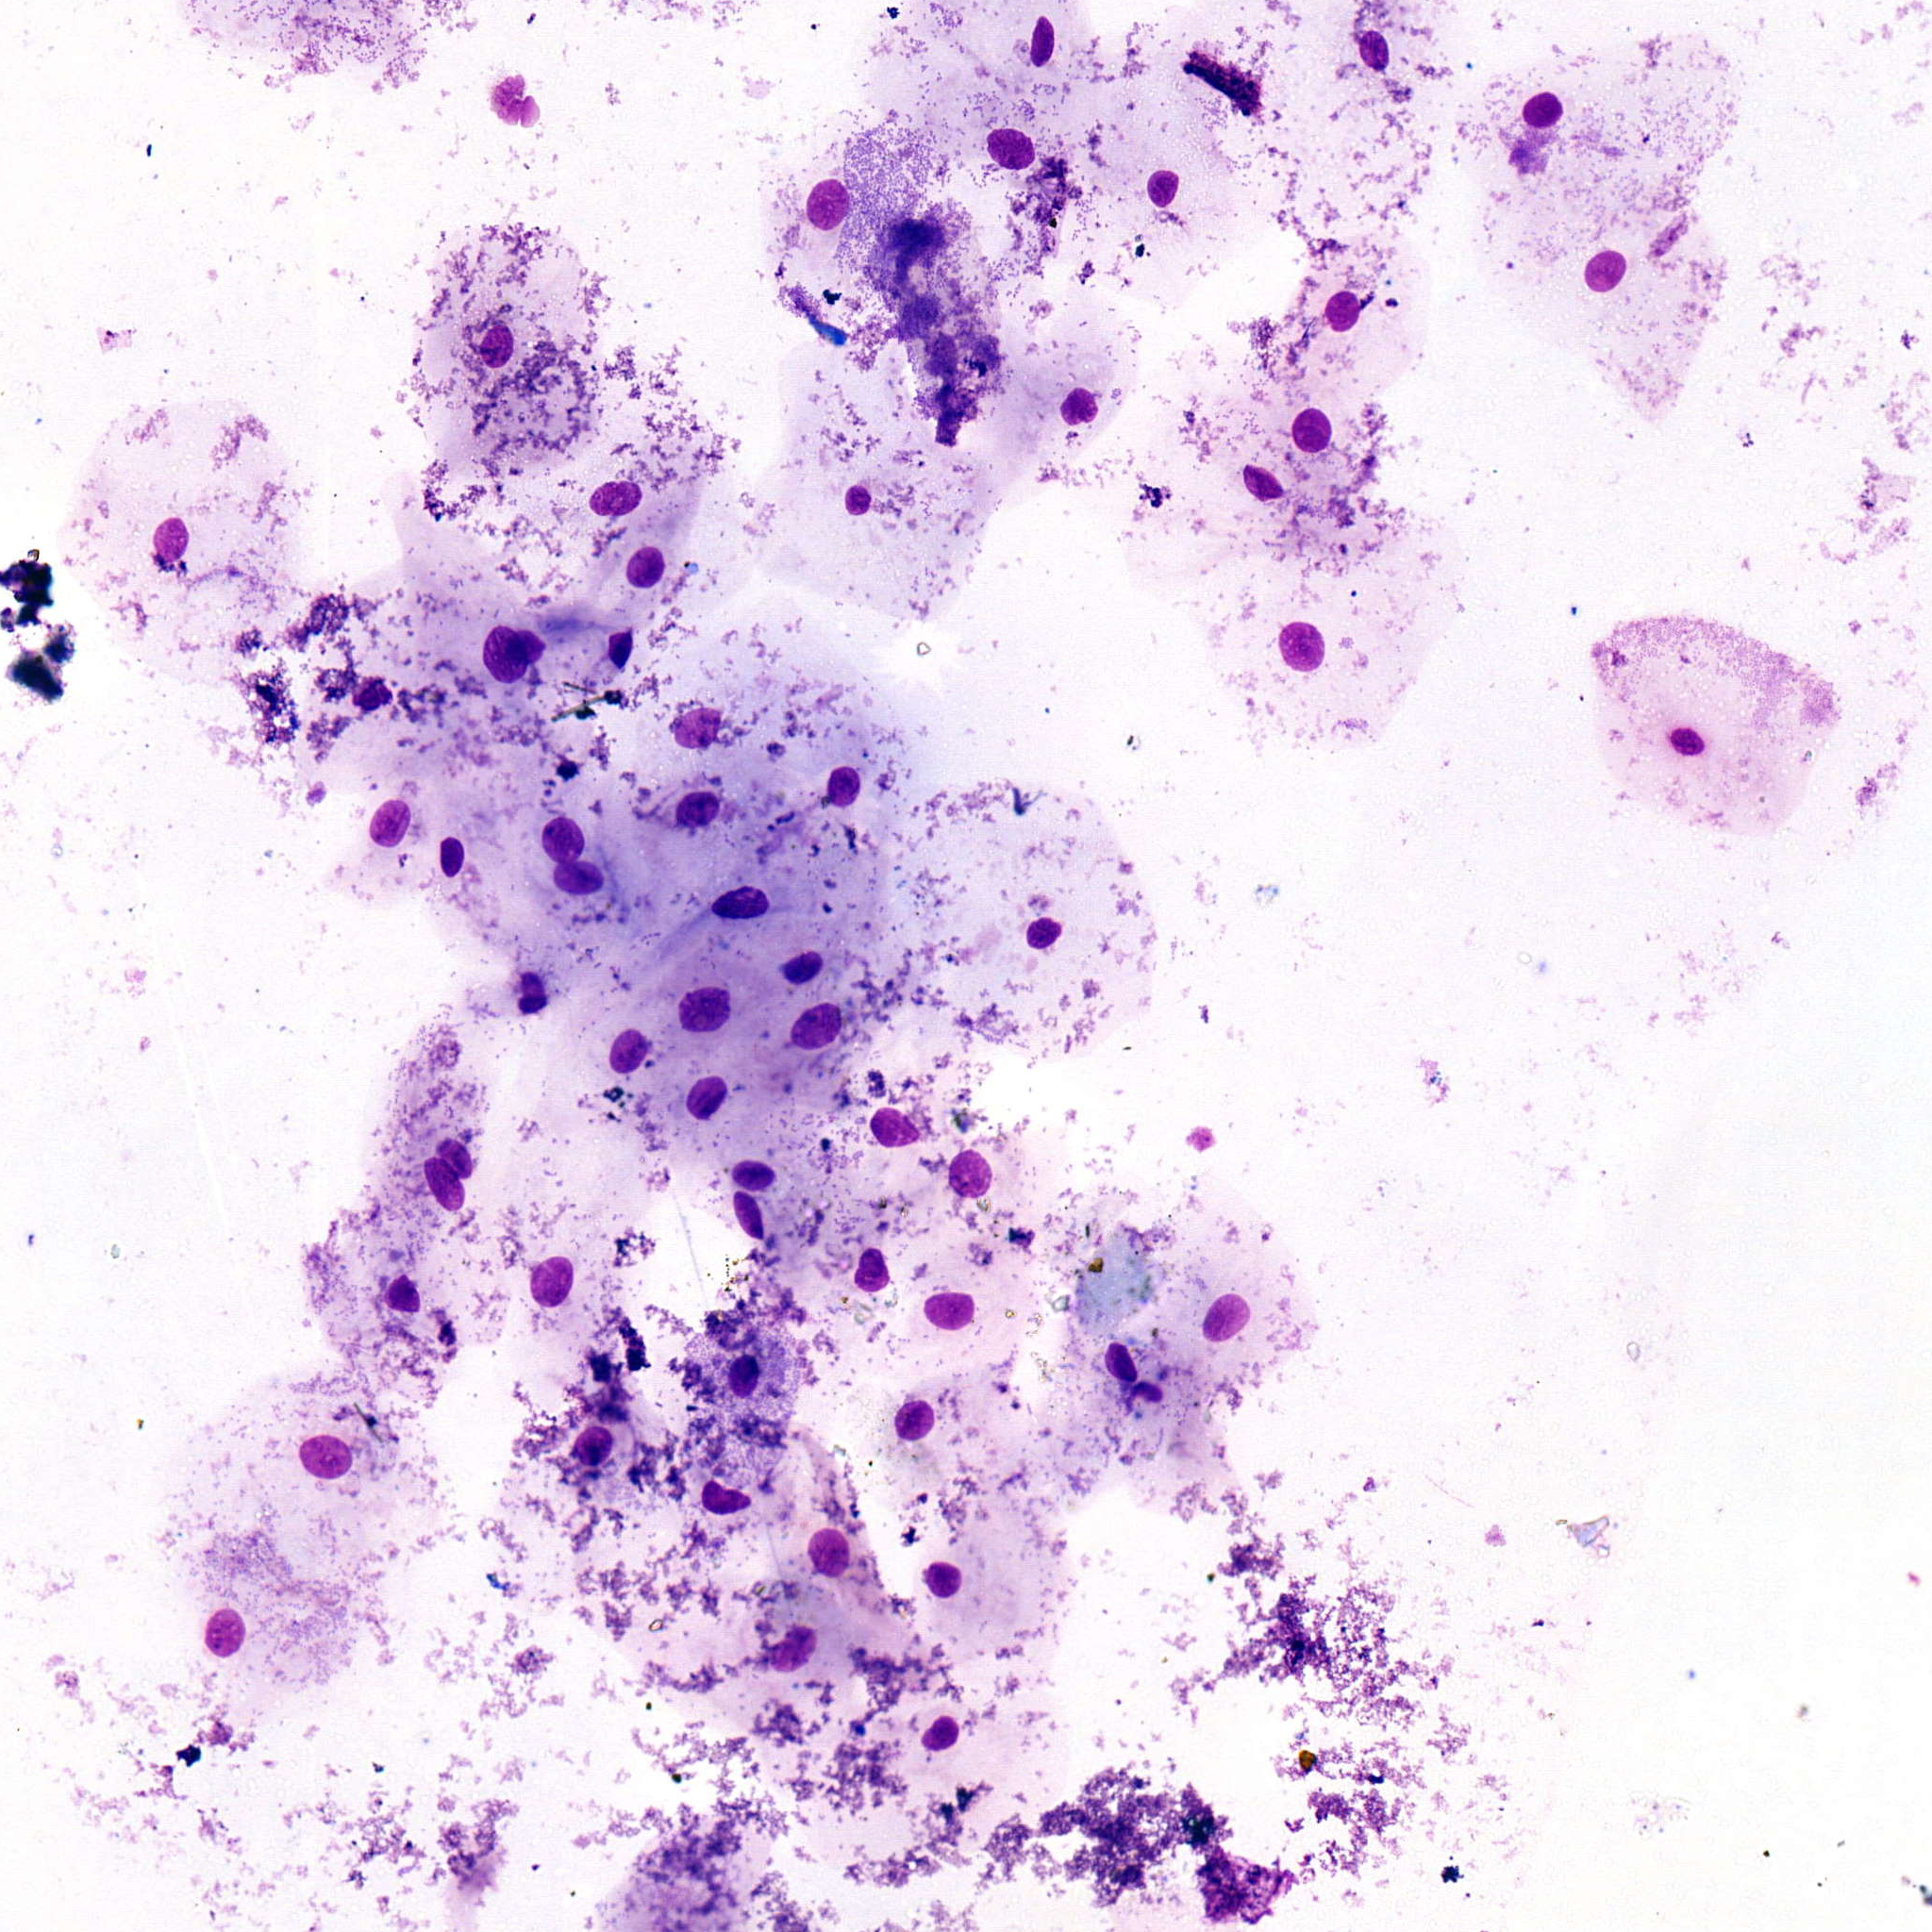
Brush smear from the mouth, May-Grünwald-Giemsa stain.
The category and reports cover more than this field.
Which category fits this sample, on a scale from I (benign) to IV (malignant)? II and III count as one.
Category I: normal or benign squamous epithelial cells, no cytological atypia.
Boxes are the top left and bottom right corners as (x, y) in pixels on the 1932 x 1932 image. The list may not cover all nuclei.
Nuclei: (1032, 17), (1055, 65); (1359, 32), (1388, 68); (1522, 92), (1562, 127); (986, 128), (1034, 169); (1145, 169), (1178, 207); (804, 178), (848, 229); (1583, 250), (1626, 291); (1324, 291), (1365, 331); (478, 320), (513, 367); (1059, 387), (1097, 425); (1291, 408), (1332, 452); (1242, 463), (1283, 501); (589, 480), (641, 515); (845, 485), (872, 514); (151, 516), (188, 570); (625, 546), (664, 586); (1278, 622), (1324, 671); (483, 627), (528, 682); (669, 707), (721, 748); (1669, 727), (1704, 756); (826, 766), (859, 806); (674, 791), (718, 830); (369, 799), (409, 846); (541, 815), (586, 862); (440, 838), (463, 875); (554, 860), (603, 894); (710, 886), (768, 918); (1025, 916), (1061, 948); (781, 951), (822, 984); (678, 988), (729, 1031); (791, 1003), (841, 1048); (608, 1028), (650, 1073); (686, 1076), (726, 1119); (869, 1107), (920, 1147); (437, 1140), (473, 1179); (948, 1148), (991, 1197); (731, 1159), (774, 1191); (424, 1157), (464, 1210); (733, 1190), (763, 1240); (854, 1247), (889, 1291); (530, 1257), (573, 1306); (924, 1291), (974, 1329); (1202, 1292), (1249, 1341); (728, 1356), (758, 1396); (893, 1400), (934, 1440); (570, 1425), (615, 1464); (299, 1434), (351, 1478); (808, 1527), (849, 1576); (924, 1561), (961, 1596); (203, 1607), (244, 1657); (920, 1715), (959, 1751)
Patient's initial cytology report: Normal.
Review of this slide: Normal.